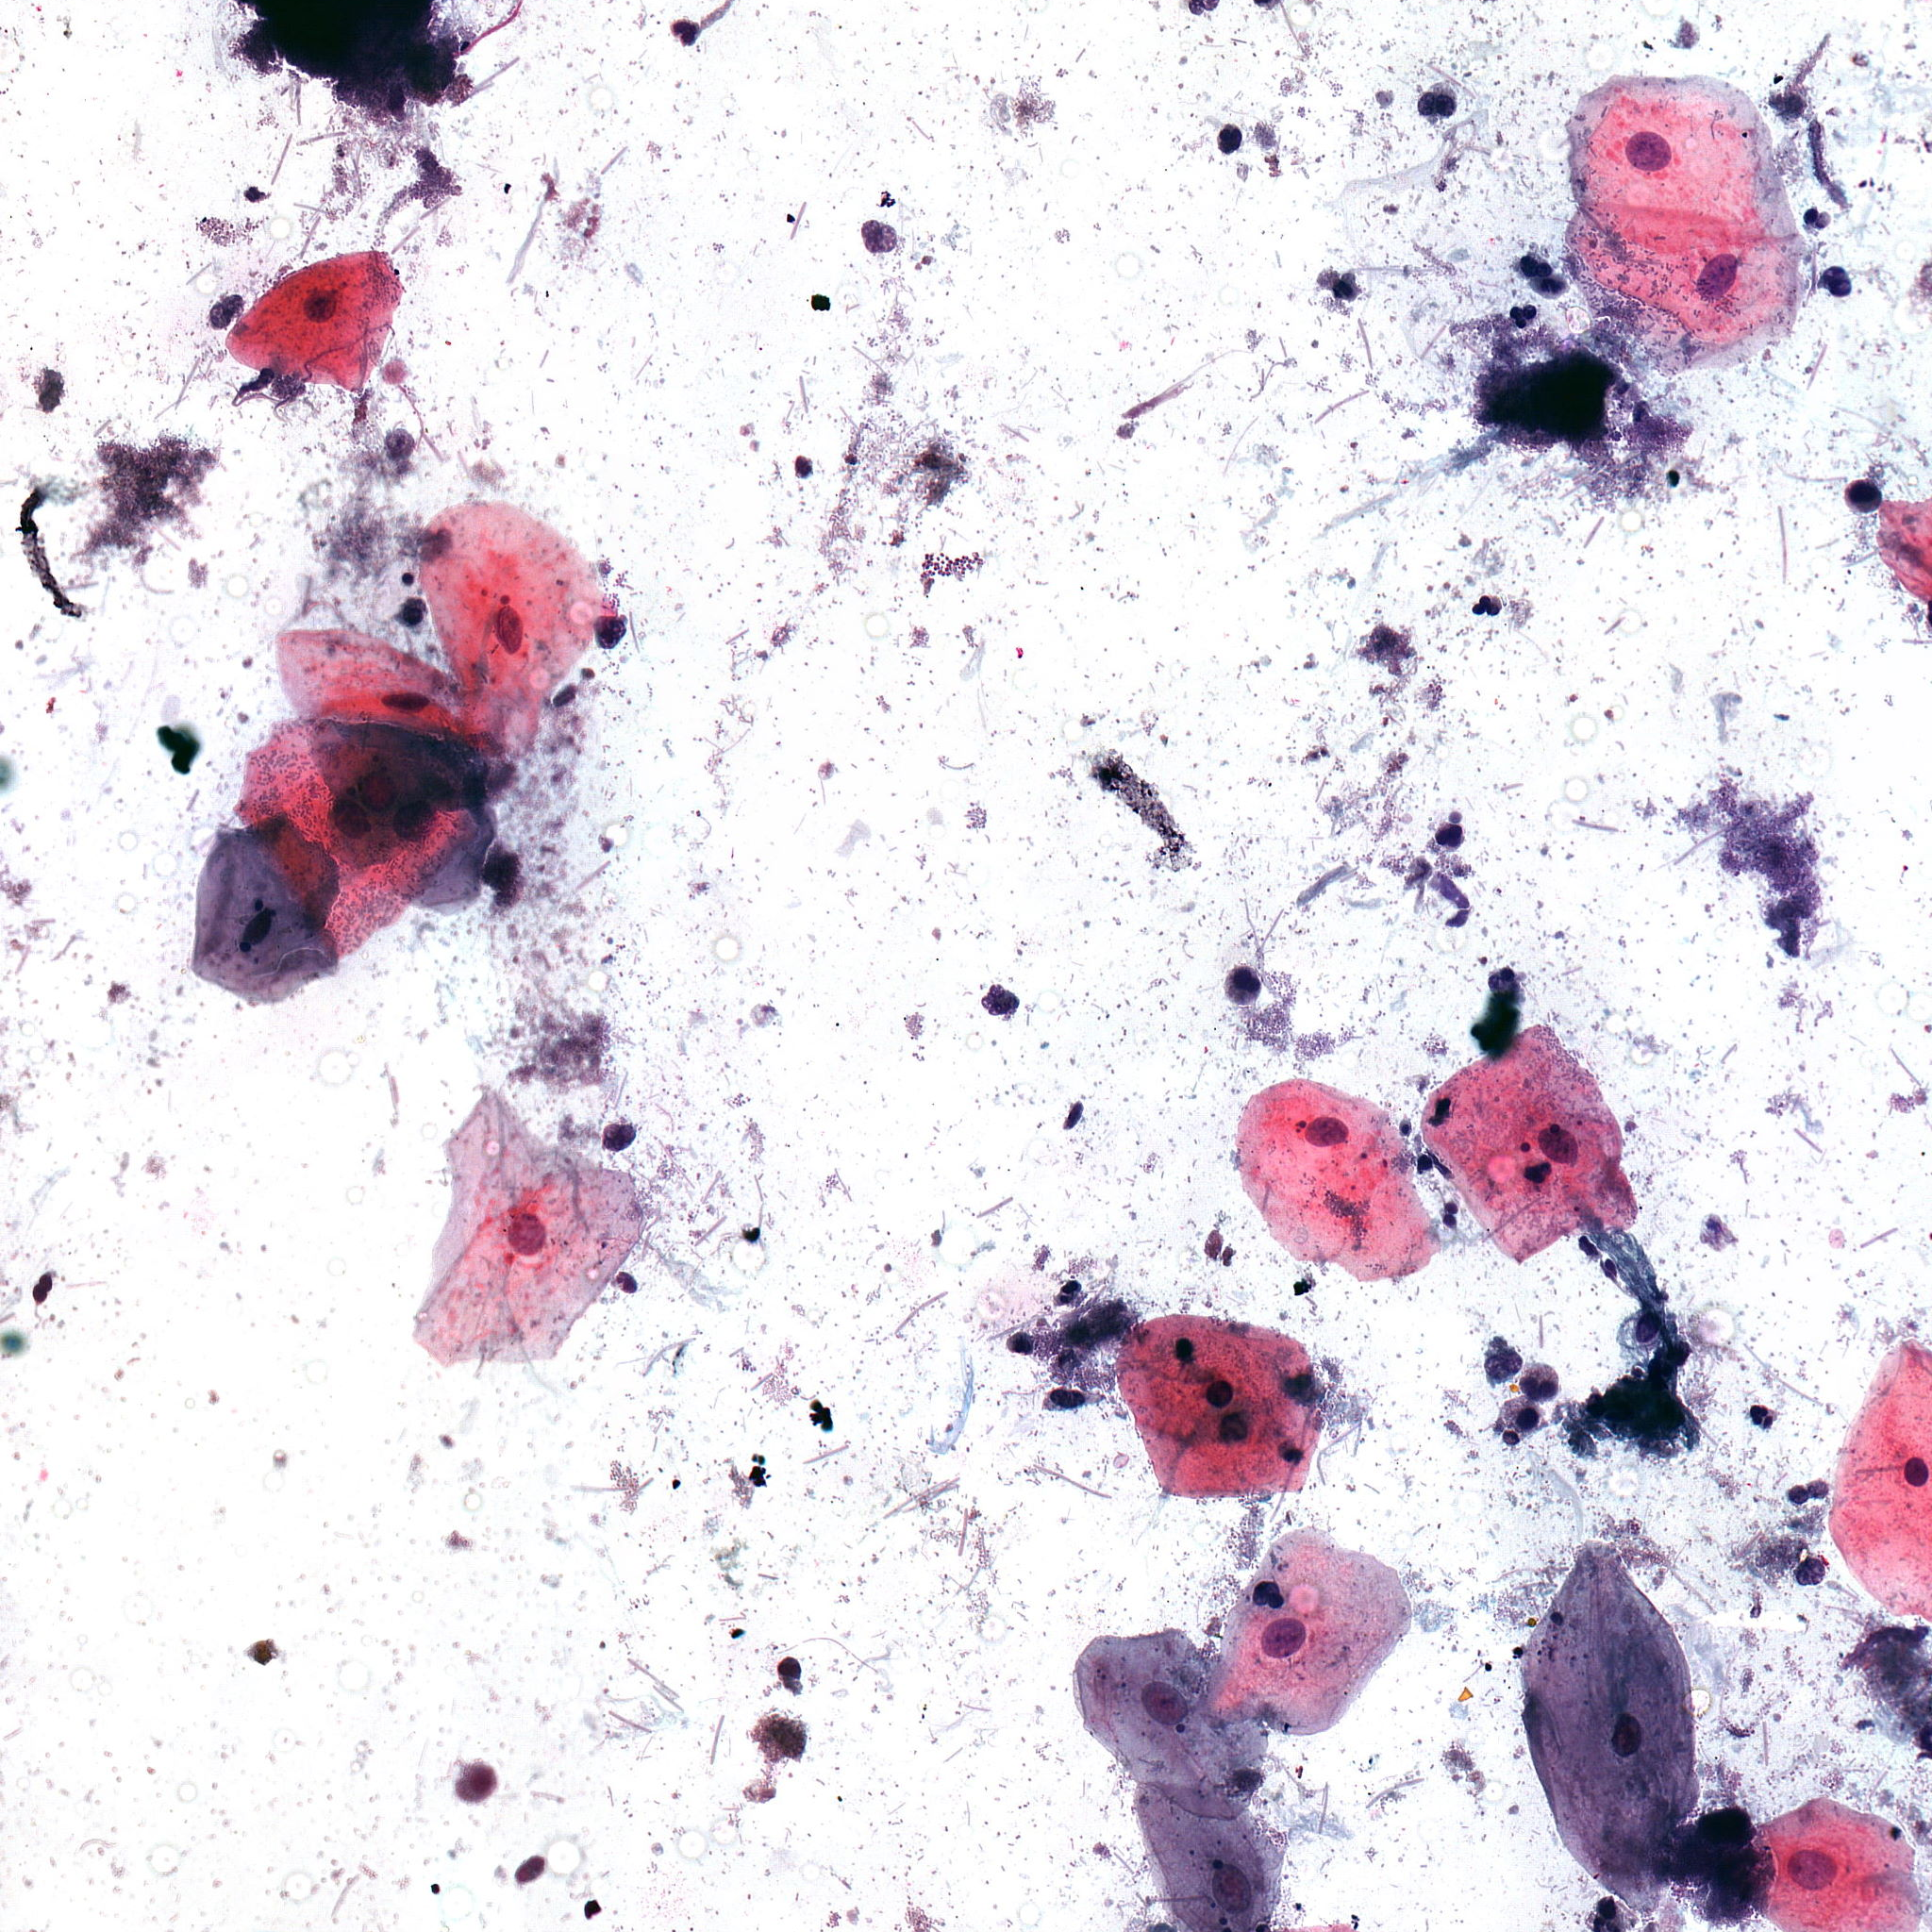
Oral exfoliative cytology (brush sample), Papanicolaou stain.
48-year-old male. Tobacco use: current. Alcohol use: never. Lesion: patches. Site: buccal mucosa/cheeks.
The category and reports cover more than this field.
Cytological category of the sample: I of IV, normal or benign squamous epithelial cells, no cytological atypia.
Original report on the patient: Normal.
Later read of this slide: NILM.
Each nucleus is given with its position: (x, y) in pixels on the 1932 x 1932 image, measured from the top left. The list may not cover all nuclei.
Nuclei: (1650, 152); (1718, 277); (320, 306); (510, 629); (378, 791); (352, 820); (413, 823); (257, 927); (1327, 1131); (1558, 1146); (528, 1234); (1221, 1395); (1235, 1427); (1916, 1473); (1283, 1638); (1164, 1703); (1627, 1735); (1811, 1870); (1233, 1890)